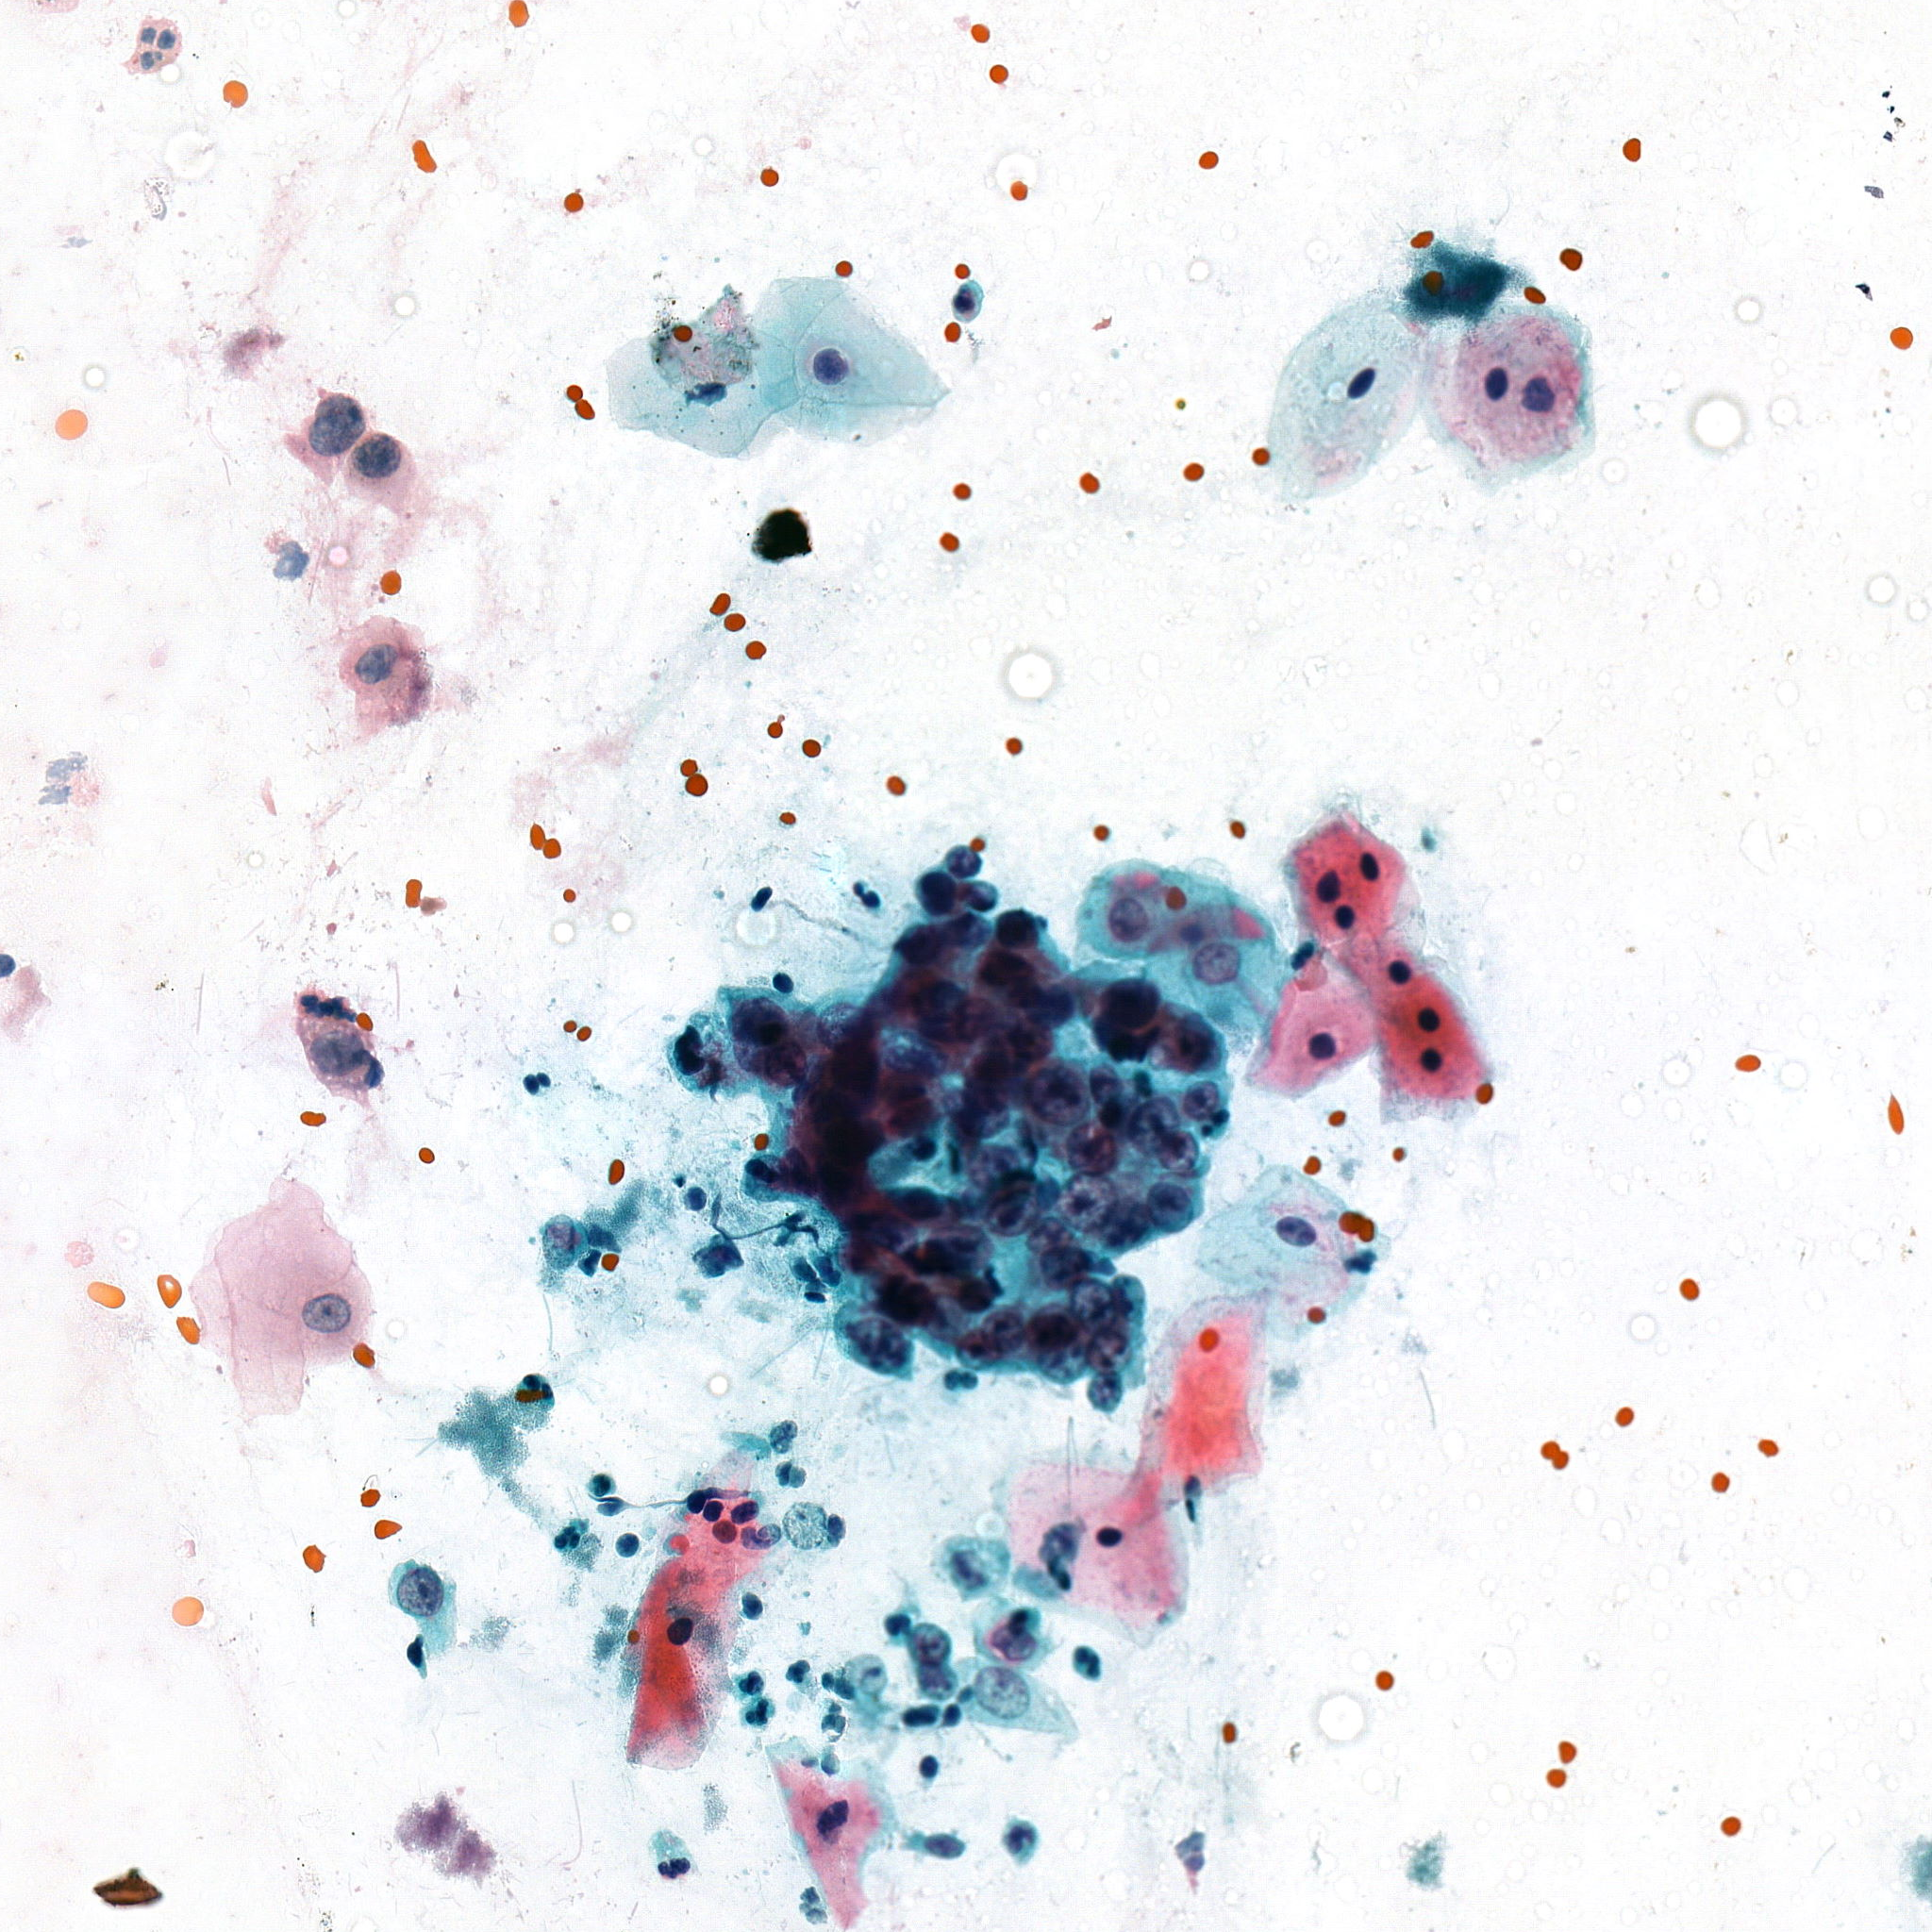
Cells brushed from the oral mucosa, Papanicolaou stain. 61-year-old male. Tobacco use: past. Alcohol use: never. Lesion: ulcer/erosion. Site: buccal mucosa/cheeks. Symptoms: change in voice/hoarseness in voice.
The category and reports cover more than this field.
Sample category II or III (scale I to IV): changes from mild to suspicious, short of a definite malignant diagnosis.
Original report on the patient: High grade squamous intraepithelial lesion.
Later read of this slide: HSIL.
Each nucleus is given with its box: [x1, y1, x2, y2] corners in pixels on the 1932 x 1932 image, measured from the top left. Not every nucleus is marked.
Nuclei: [813, 350, 848, 384]; [1485, 368, 1507, 399]; [1346, 368, 1374, 400]; [1523, 376, 1555, 412]; [310, 396, 364, 454]; [354, 434, 402, 478]; [354, 644, 397, 683]; [950, 851, 981, 878]; [1360, 852, 1379, 882]; [1316, 871, 1341, 903]; [919, 872, 955, 915]; [1335, 905, 1356, 930]; [1108, 898, 1148, 941]; [996, 910, 1038, 949]; [1290, 942, 1314, 970]; [1191, 944, 1240, 985]; [1388, 961, 1410, 984]; [1108, 977, 1160, 1027]; [1418, 1008, 1440, 1033]; [733, 1000, 788, 1046]; [1309, 1033, 1337, 1059]; [308, 1030, 362, 1077]; [1421, 1048, 1442, 1073]; [766, 1043, 808, 1086]; [1183, 1083, 1218, 1121]; [1159, 1134, 1197, 1173]; [1150, 1182, 1192, 1224]; [989, 1191, 1040, 1237]; [1275, 1215, 1316, 1247]; [548, 1224, 581, 1249]; [302, 1294, 350, 1333]; [849, 1319, 908, 1372]; [398, 1567, 445, 1614]; [989, 1624, 1033, 1660]; [976, 1669, 1028, 1718]; [816, 1800, 850, 1842]